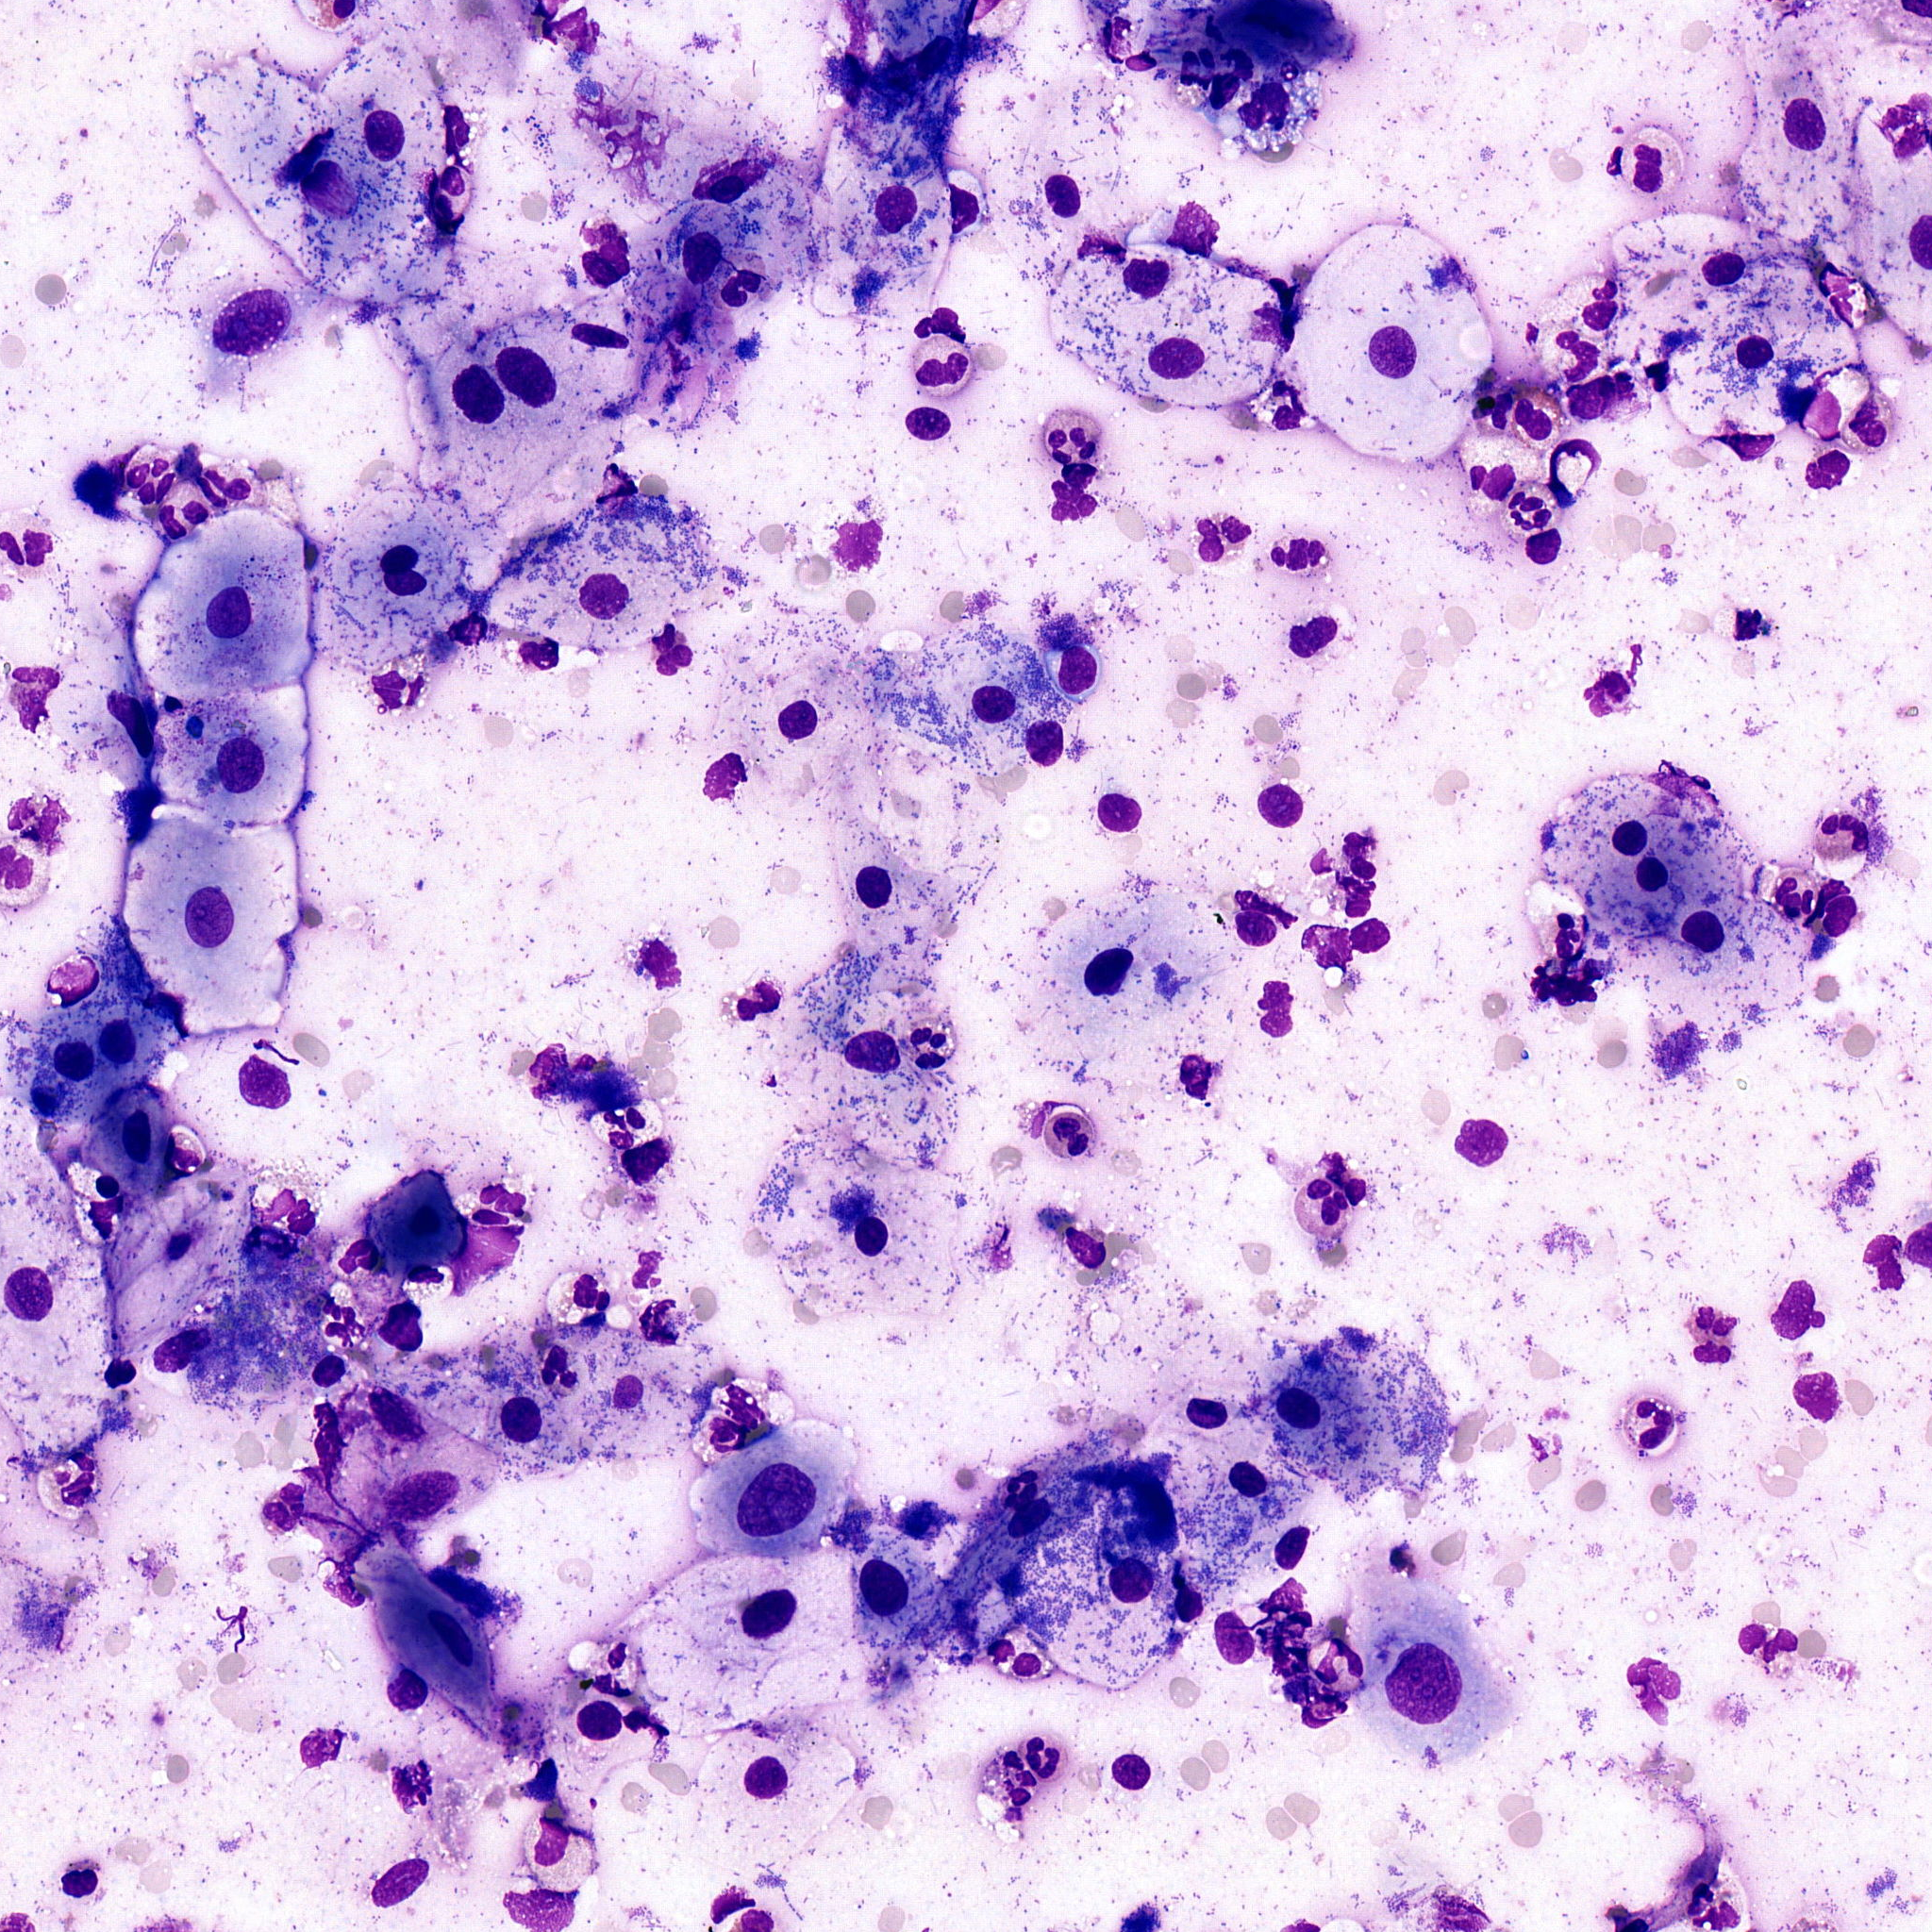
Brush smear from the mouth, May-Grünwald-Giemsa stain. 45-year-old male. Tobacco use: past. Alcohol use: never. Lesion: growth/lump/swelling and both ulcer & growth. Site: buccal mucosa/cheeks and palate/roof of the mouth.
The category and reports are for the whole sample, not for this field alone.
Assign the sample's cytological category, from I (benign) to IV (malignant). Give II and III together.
Category II or III: mild changes up to atypical or suspicious cells, not definitely malignant.
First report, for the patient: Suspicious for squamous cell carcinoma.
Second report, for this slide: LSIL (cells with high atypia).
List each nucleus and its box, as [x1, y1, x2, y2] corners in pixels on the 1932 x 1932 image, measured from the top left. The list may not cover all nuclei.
Nuclei: [1901, 0, 1931, 18]; [1783, 98, 1825, 150]; [363, 110, 405, 160]; [710, 175, 744, 202]; [303, 159, 356, 219]; [1045, 175, 1079, 218]; [875, 182, 917, 233]; [1909, 215, 1931, 269]; [682, 231, 722, 284]; [1701, 251, 1745, 286]; [1736, 333, 1773, 369]; [1368, 325, 1416, 378]; [1148, 335, 1204, 378]; [495, 346, 556, 408]; [452, 364, 504, 423]; [908, 408, 947, 437]; [382, 547, 417, 573]; [385, 572, 425, 594]; [581, 576, 625, 614]; [206, 587, 252, 638]; [976, 690, 1010, 718]; [777, 699, 817, 740]; [216, 737, 264, 792]; [1611, 820, 1646, 855]; [1640, 858, 1667, 891]; [858, 869, 889, 905]; [184, 886, 233, 946]; [1681, 910, 1724, 952]; [1087, 950, 1129, 991]; [846, 1034, 899, 1069]; [122, 1109, 150, 1162]; [410, 1207, 441, 1234]; [856, 1218, 887, 1254]; [162, 1231, 193, 1261]; [6, 1268, 52, 1318]; [613, 1374, 643, 1408]; [1275, 1387, 1320, 1428]; [1185, 1398, 1227, 1428]; [500, 1396, 541, 1441]; [1228, 1461, 1265, 1497]; [736, 1463, 815, 1536]; [1276, 1528, 1306, 1565]; [1108, 1557, 1156, 1602]; [858, 1559, 908, 1615]; [741, 1589, 796, 1639]; [1216, 1613, 1254, 1659]; [430, 1610, 474, 1665]; [580, 1703, 619, 1736]; [1114, 1756, 1149, 1789]; [744, 1757, 786, 1796]; [372, 1858, 428, 1906]